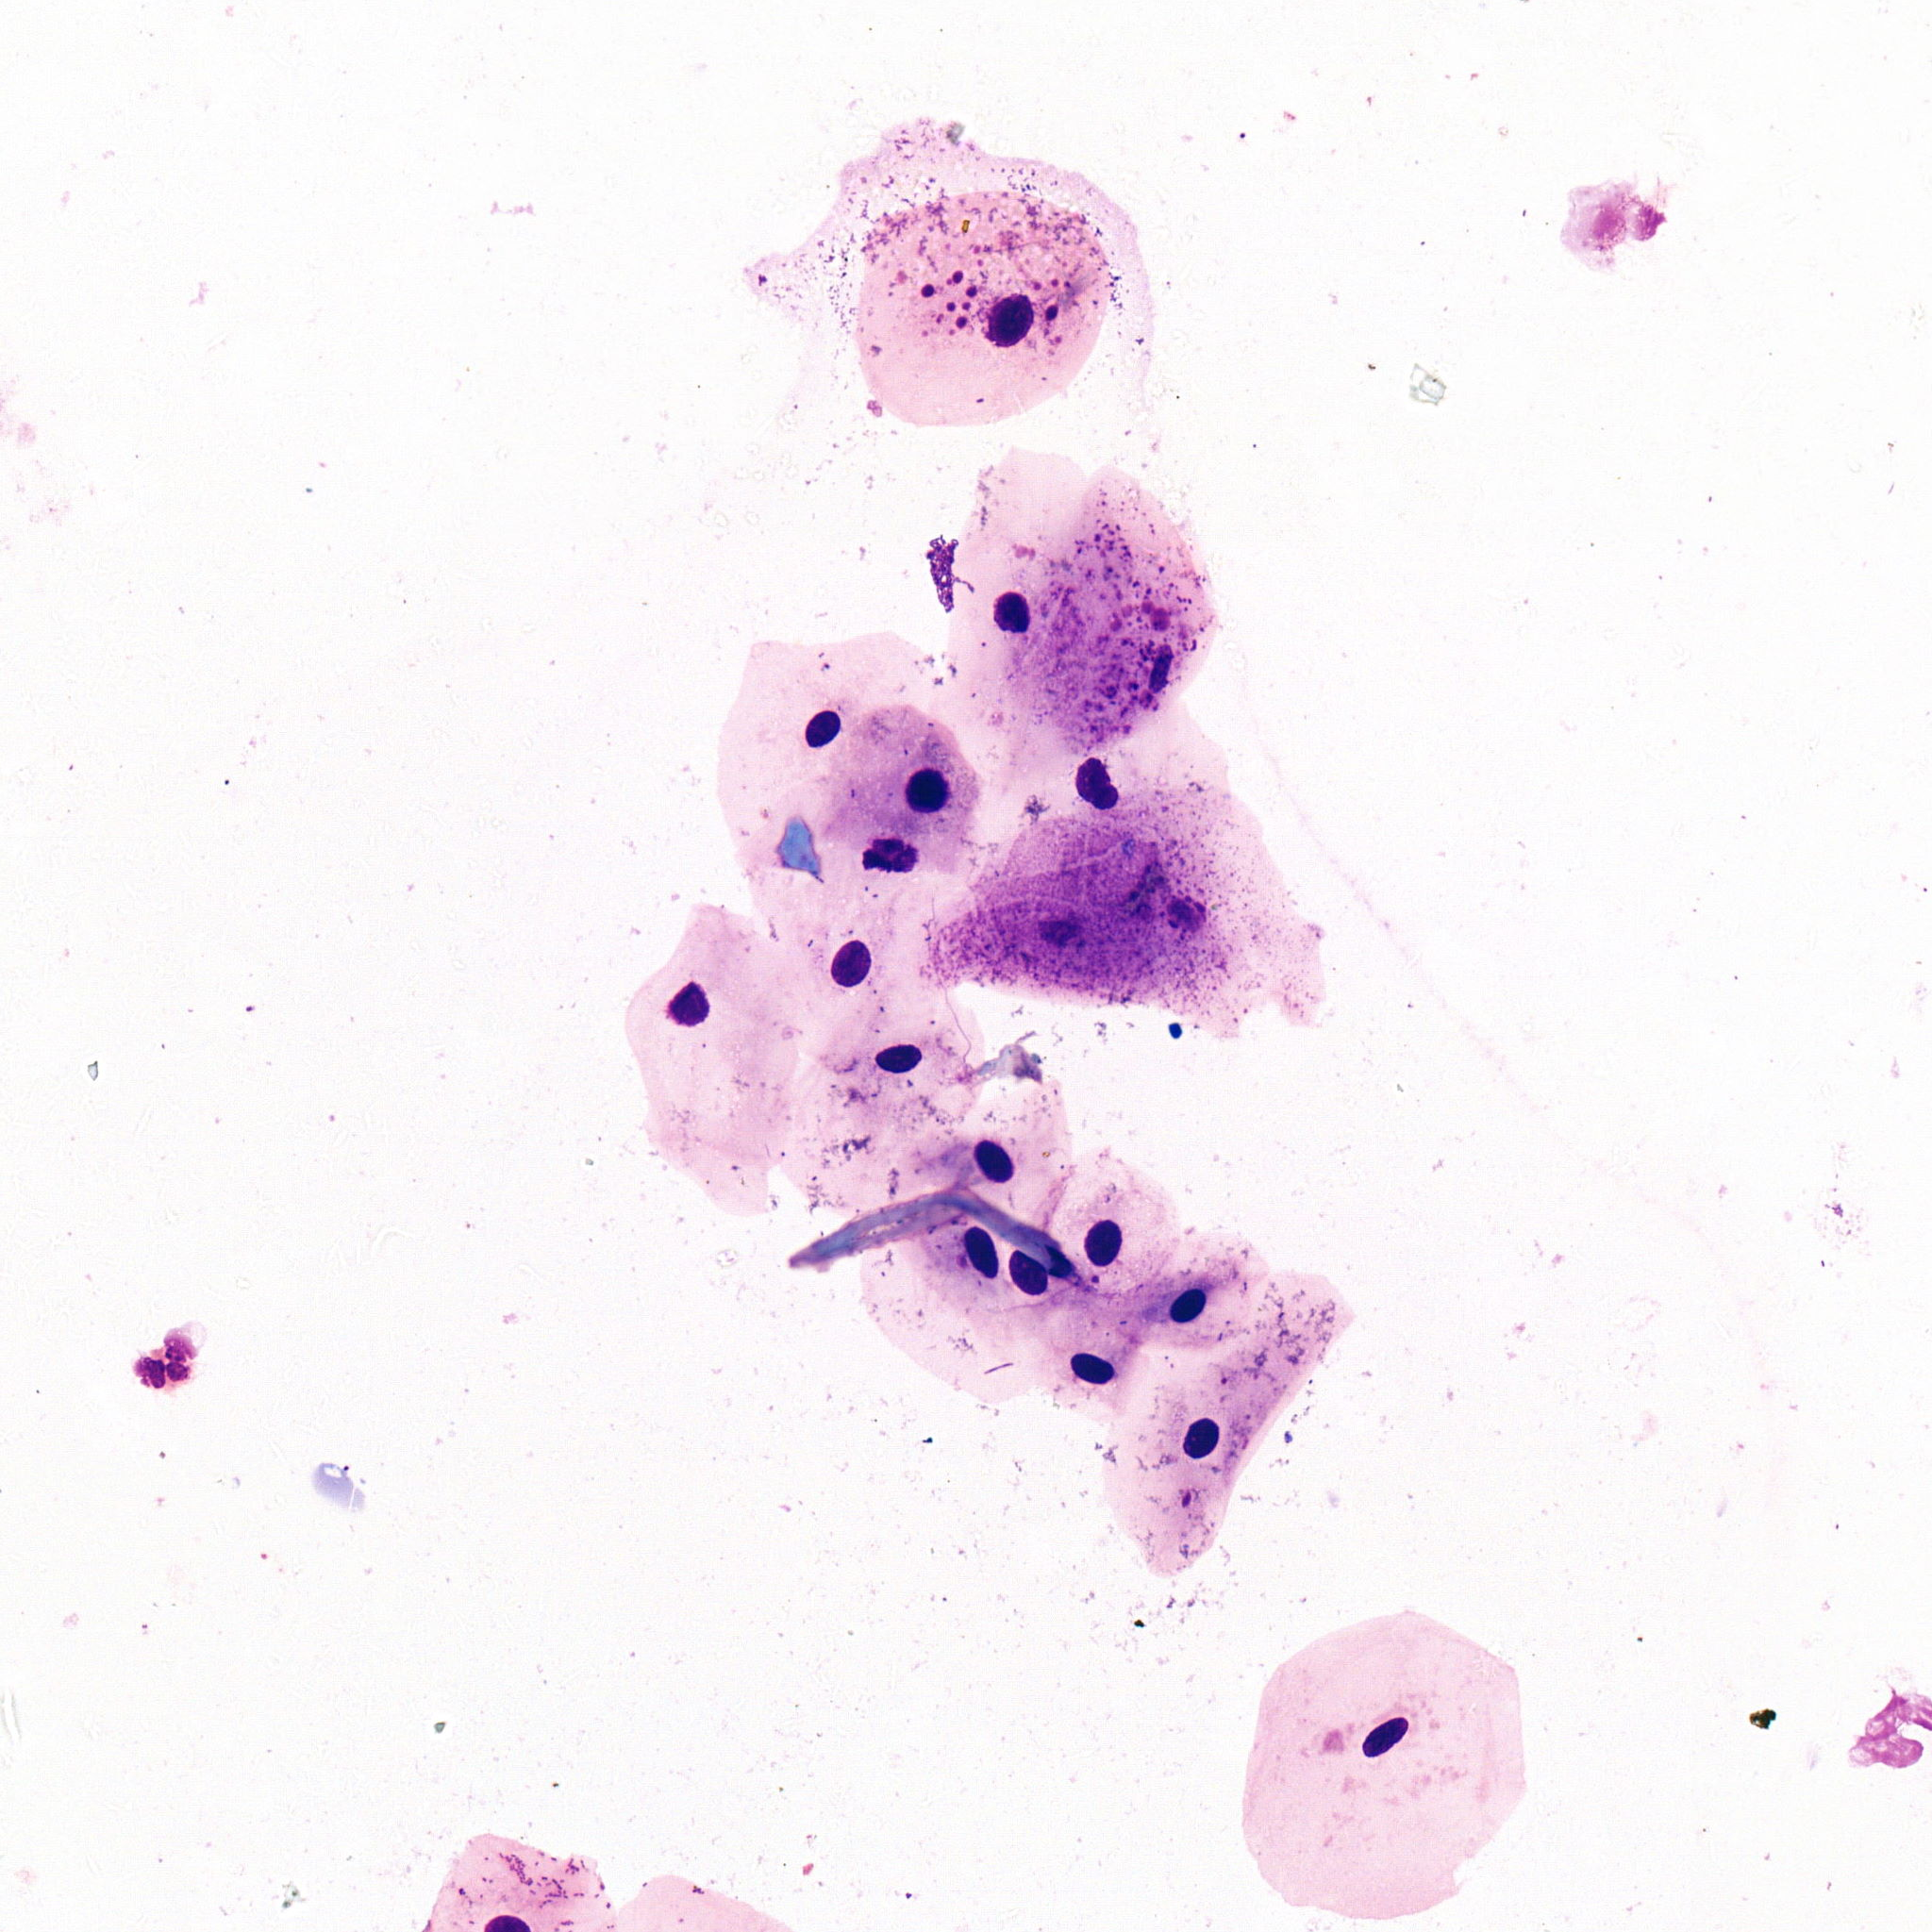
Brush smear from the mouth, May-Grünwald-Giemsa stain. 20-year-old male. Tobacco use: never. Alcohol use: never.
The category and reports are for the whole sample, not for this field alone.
Sample category I (scale I to IV): normal or benign squamous epithelial cells, no cytological atypia.
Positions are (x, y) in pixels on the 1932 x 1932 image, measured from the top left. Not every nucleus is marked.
Nuclei: (1010, 320); (1012, 613); (823, 729); (1097, 783); (928, 791); (891, 855); (851, 963); (689, 1004); (898, 1059); (994, 1164); (1103, 1242); (982, 1253); (1028, 1274); (1189, 1306); (1091, 1368); (1201, 1438); (1386, 1738); (507, 1924)
Patient's initial cytology report: Normal.
Review of this slide: Normal.